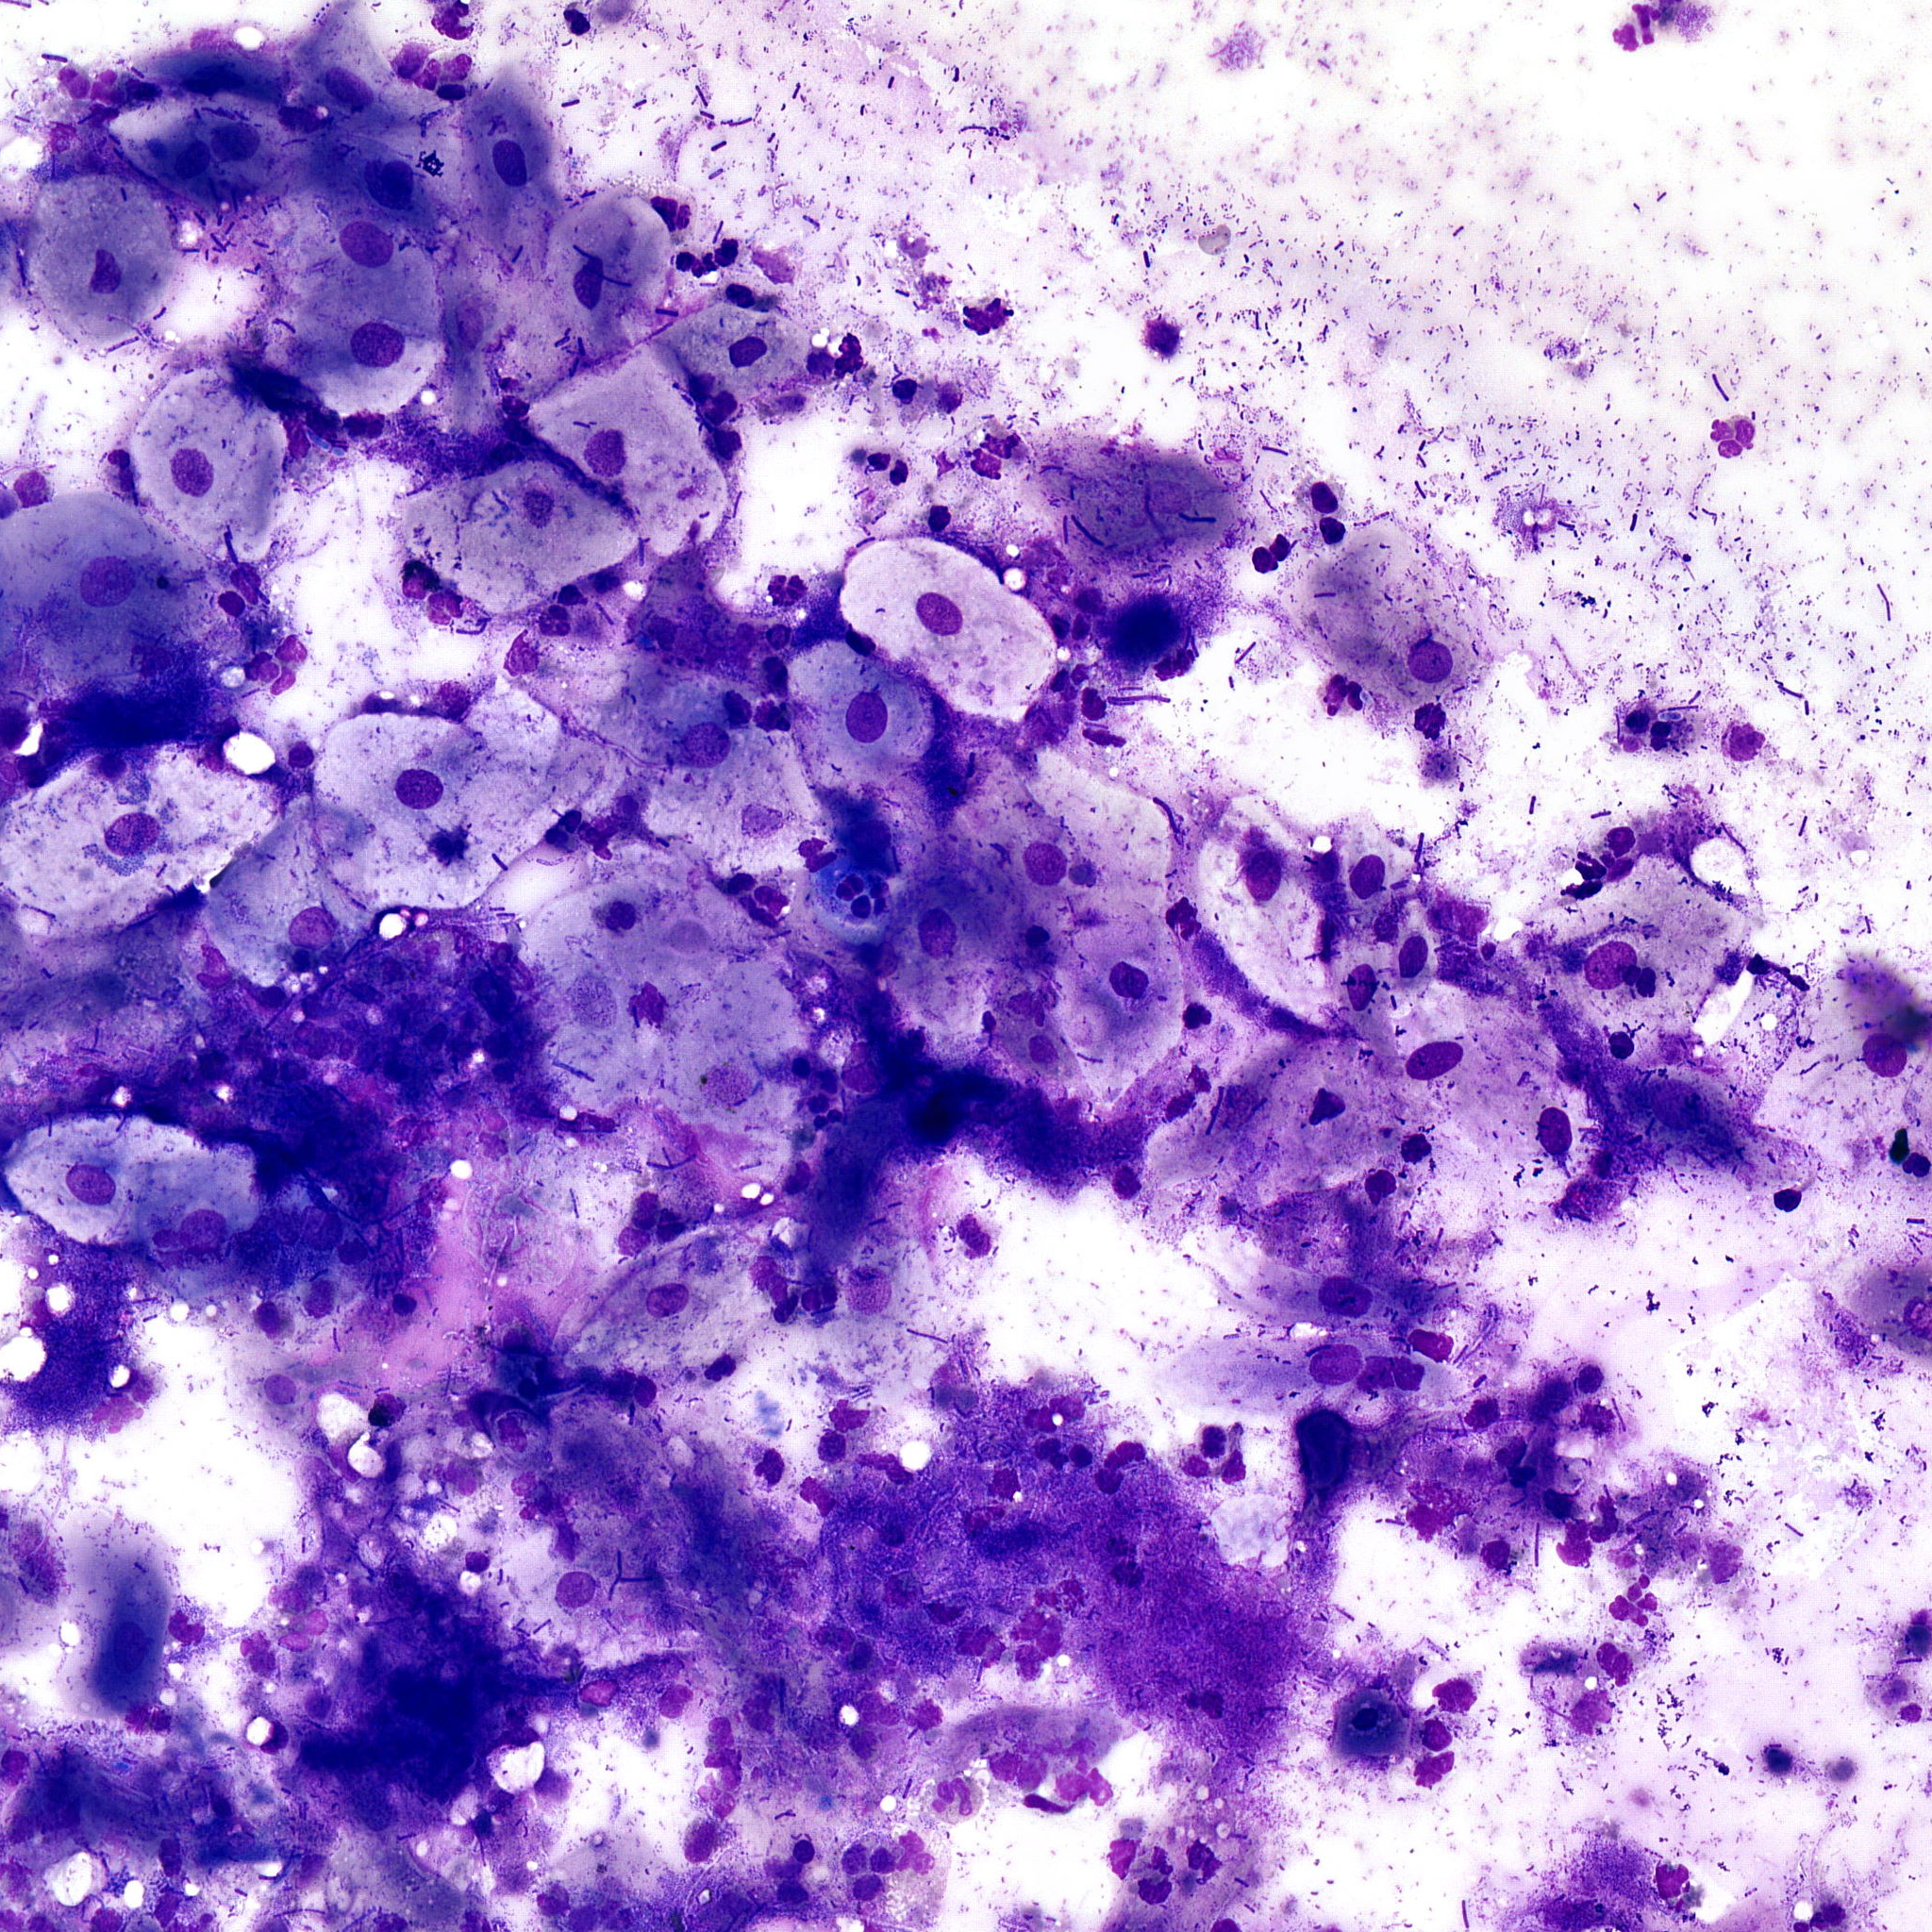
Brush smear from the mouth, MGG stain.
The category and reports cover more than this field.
Sample category II or III (scale I to IV): mild changes up to atypical or suspicious cells, not definitely malignant.
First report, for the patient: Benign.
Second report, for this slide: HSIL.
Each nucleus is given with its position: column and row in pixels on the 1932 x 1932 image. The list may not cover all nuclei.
Nuclei: column 235, row 142; column 510, row 163; column 366, row 243; column 105, row 270; column 587, row 283; column 377, row 344; column 748, row 353; column 606, row 453; column 192, row 472; column 538, row 505; column 107, row 582; column 939, row 614; column 1429, row 662; column 866, row 716; column 705, row 746; column 418, row 789; column 132, row 833; column 1044, row 864; column 1262, row 875; column 1367, row 877; column 312, row 928; column 937, row 933; column 1413, row 957; column 1610, row 966; column 1130, row 980; column 1885, row 1055; column 1434, row 1061; column 1554, row 1131; column 91, row 1184; column 203, row 1232; column 666, row 1300; column 1335, row 1365; column 281, row 1390